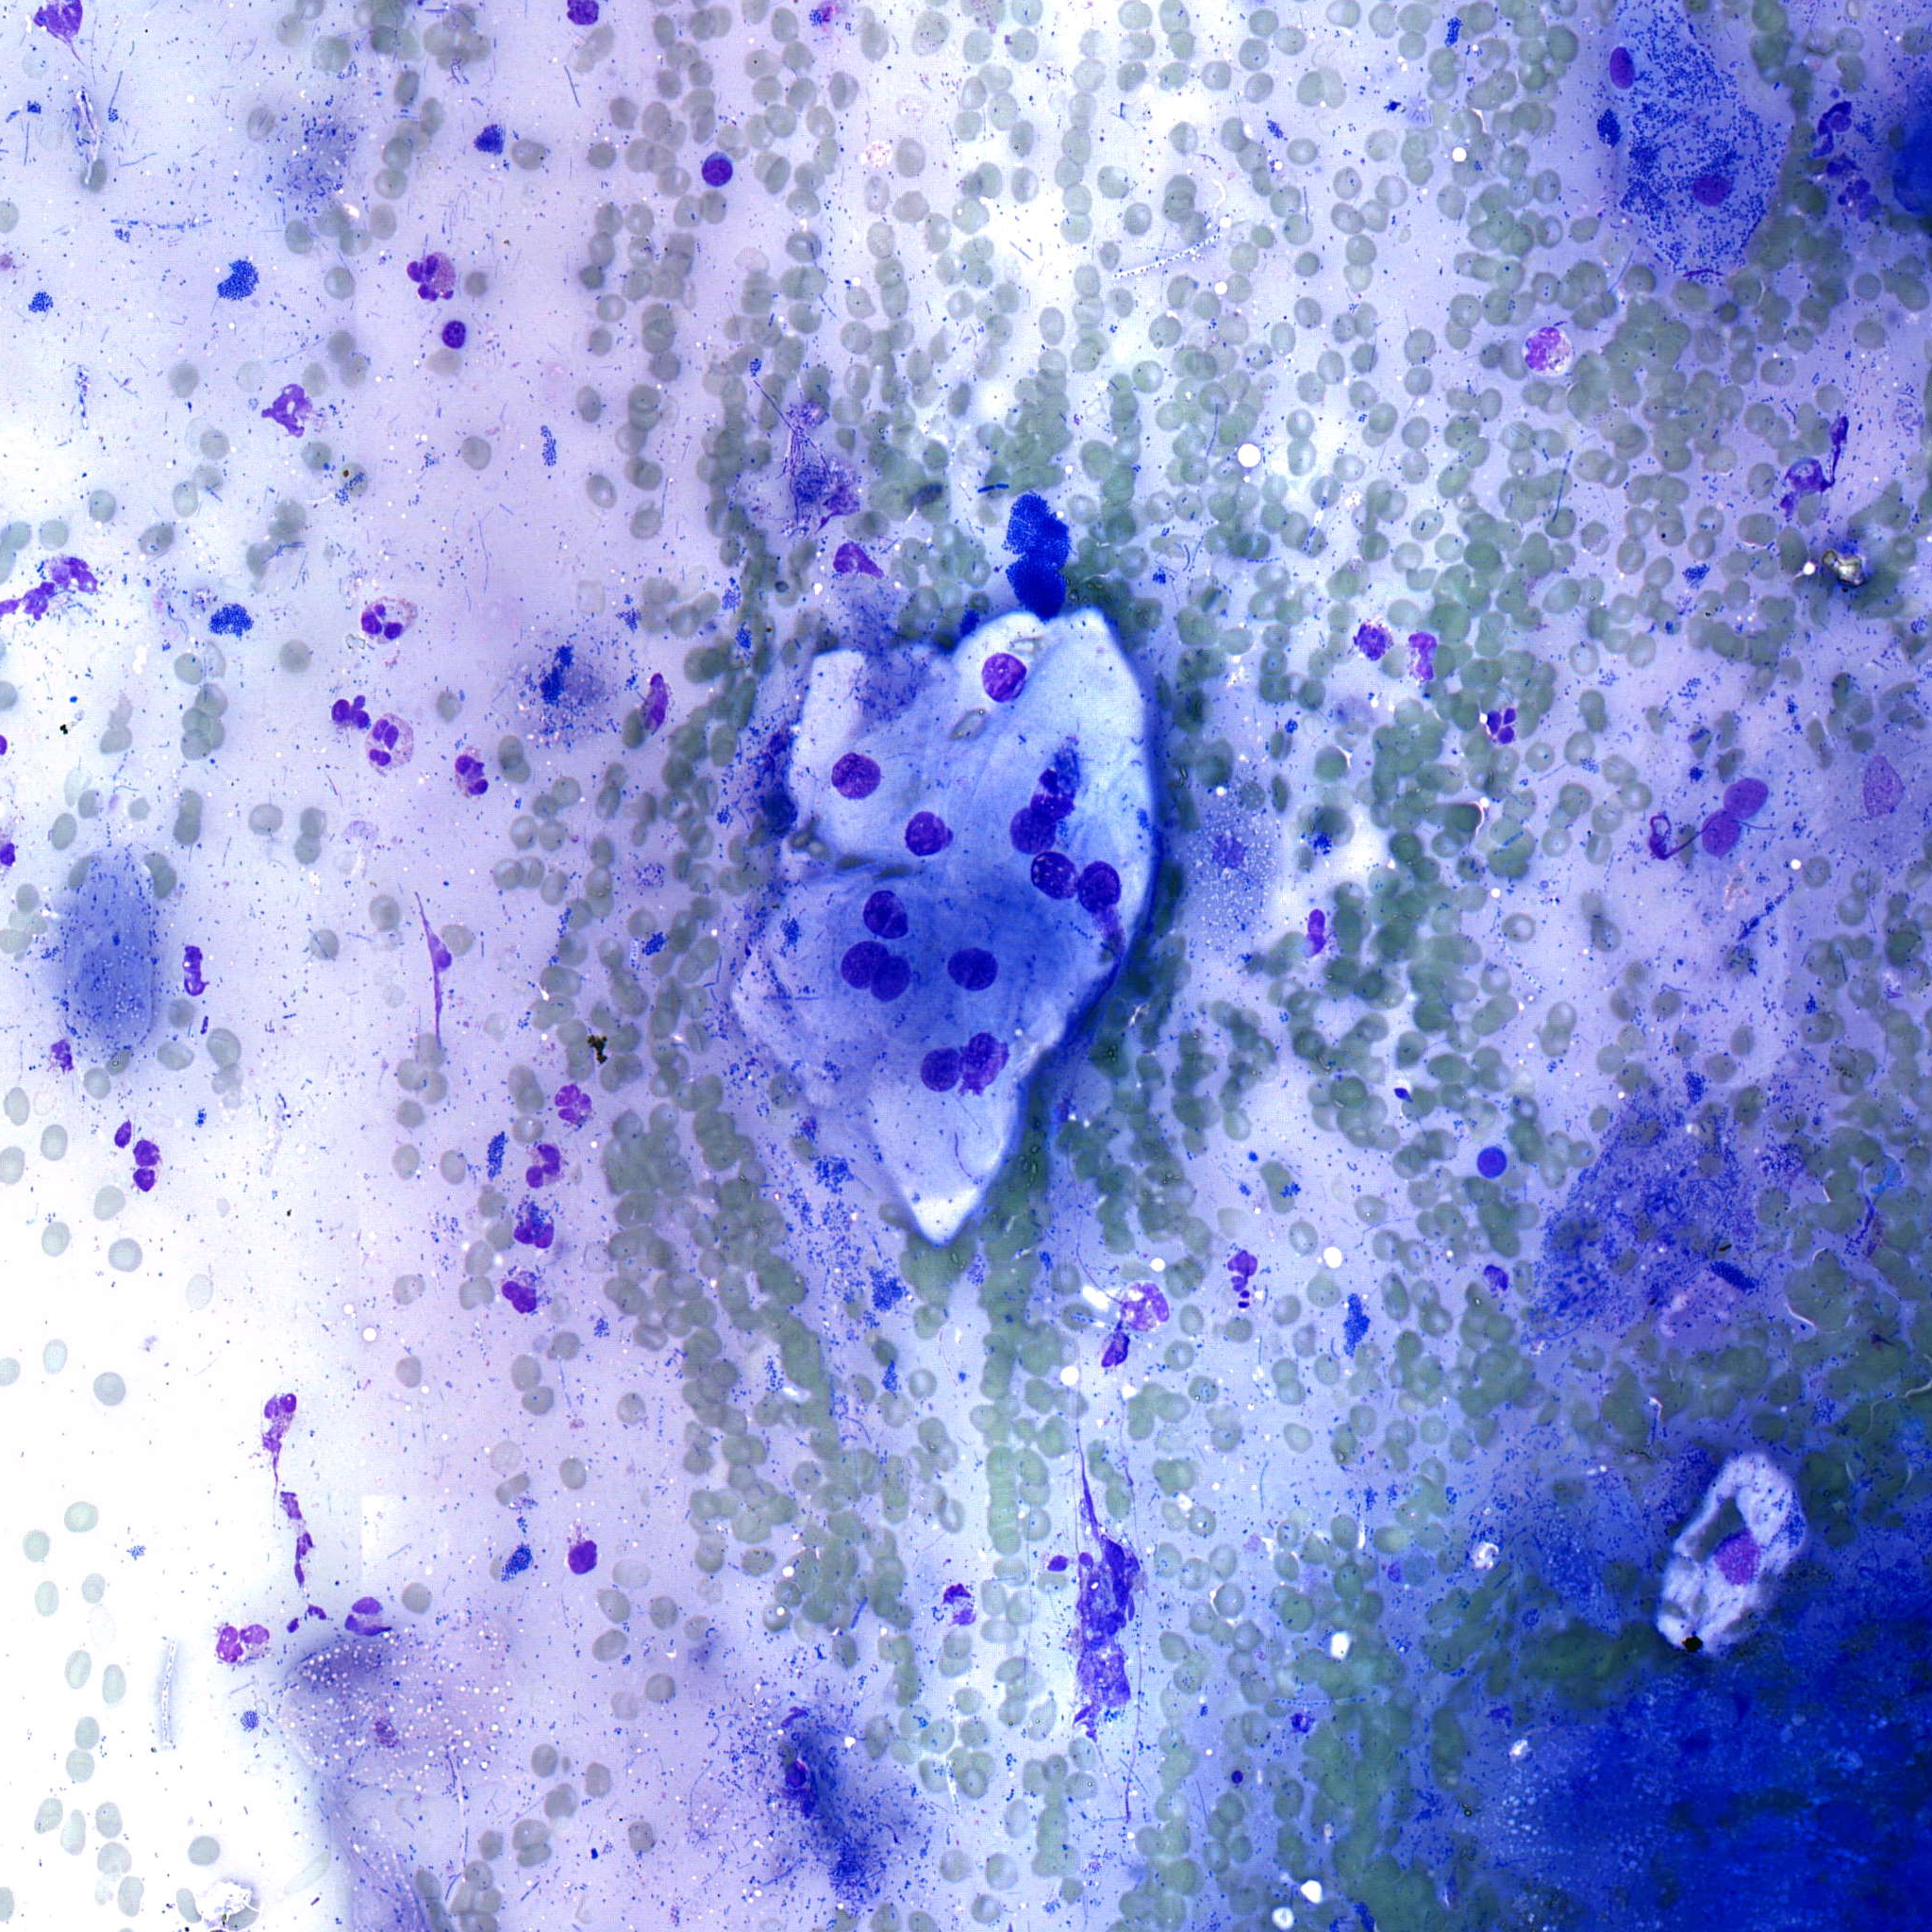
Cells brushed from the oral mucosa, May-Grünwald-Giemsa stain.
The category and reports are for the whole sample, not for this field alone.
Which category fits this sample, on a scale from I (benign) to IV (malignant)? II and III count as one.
Category II or III: mild changes up to atypical or suspicious cells, not definitely malignant.
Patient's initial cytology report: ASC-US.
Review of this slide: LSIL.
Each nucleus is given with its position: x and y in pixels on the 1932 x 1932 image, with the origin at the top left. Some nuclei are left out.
Nuclei: x=1623, y=68; x=1712, y=190; x=1005, y=676; x=856, y=775; x=1033, y=833; x=928, y=833; x=1055, y=875; x=1099, y=886; x=885, y=914; x=865, y=966; x=972, y=969; x=891, y=979; x=941, y=1069